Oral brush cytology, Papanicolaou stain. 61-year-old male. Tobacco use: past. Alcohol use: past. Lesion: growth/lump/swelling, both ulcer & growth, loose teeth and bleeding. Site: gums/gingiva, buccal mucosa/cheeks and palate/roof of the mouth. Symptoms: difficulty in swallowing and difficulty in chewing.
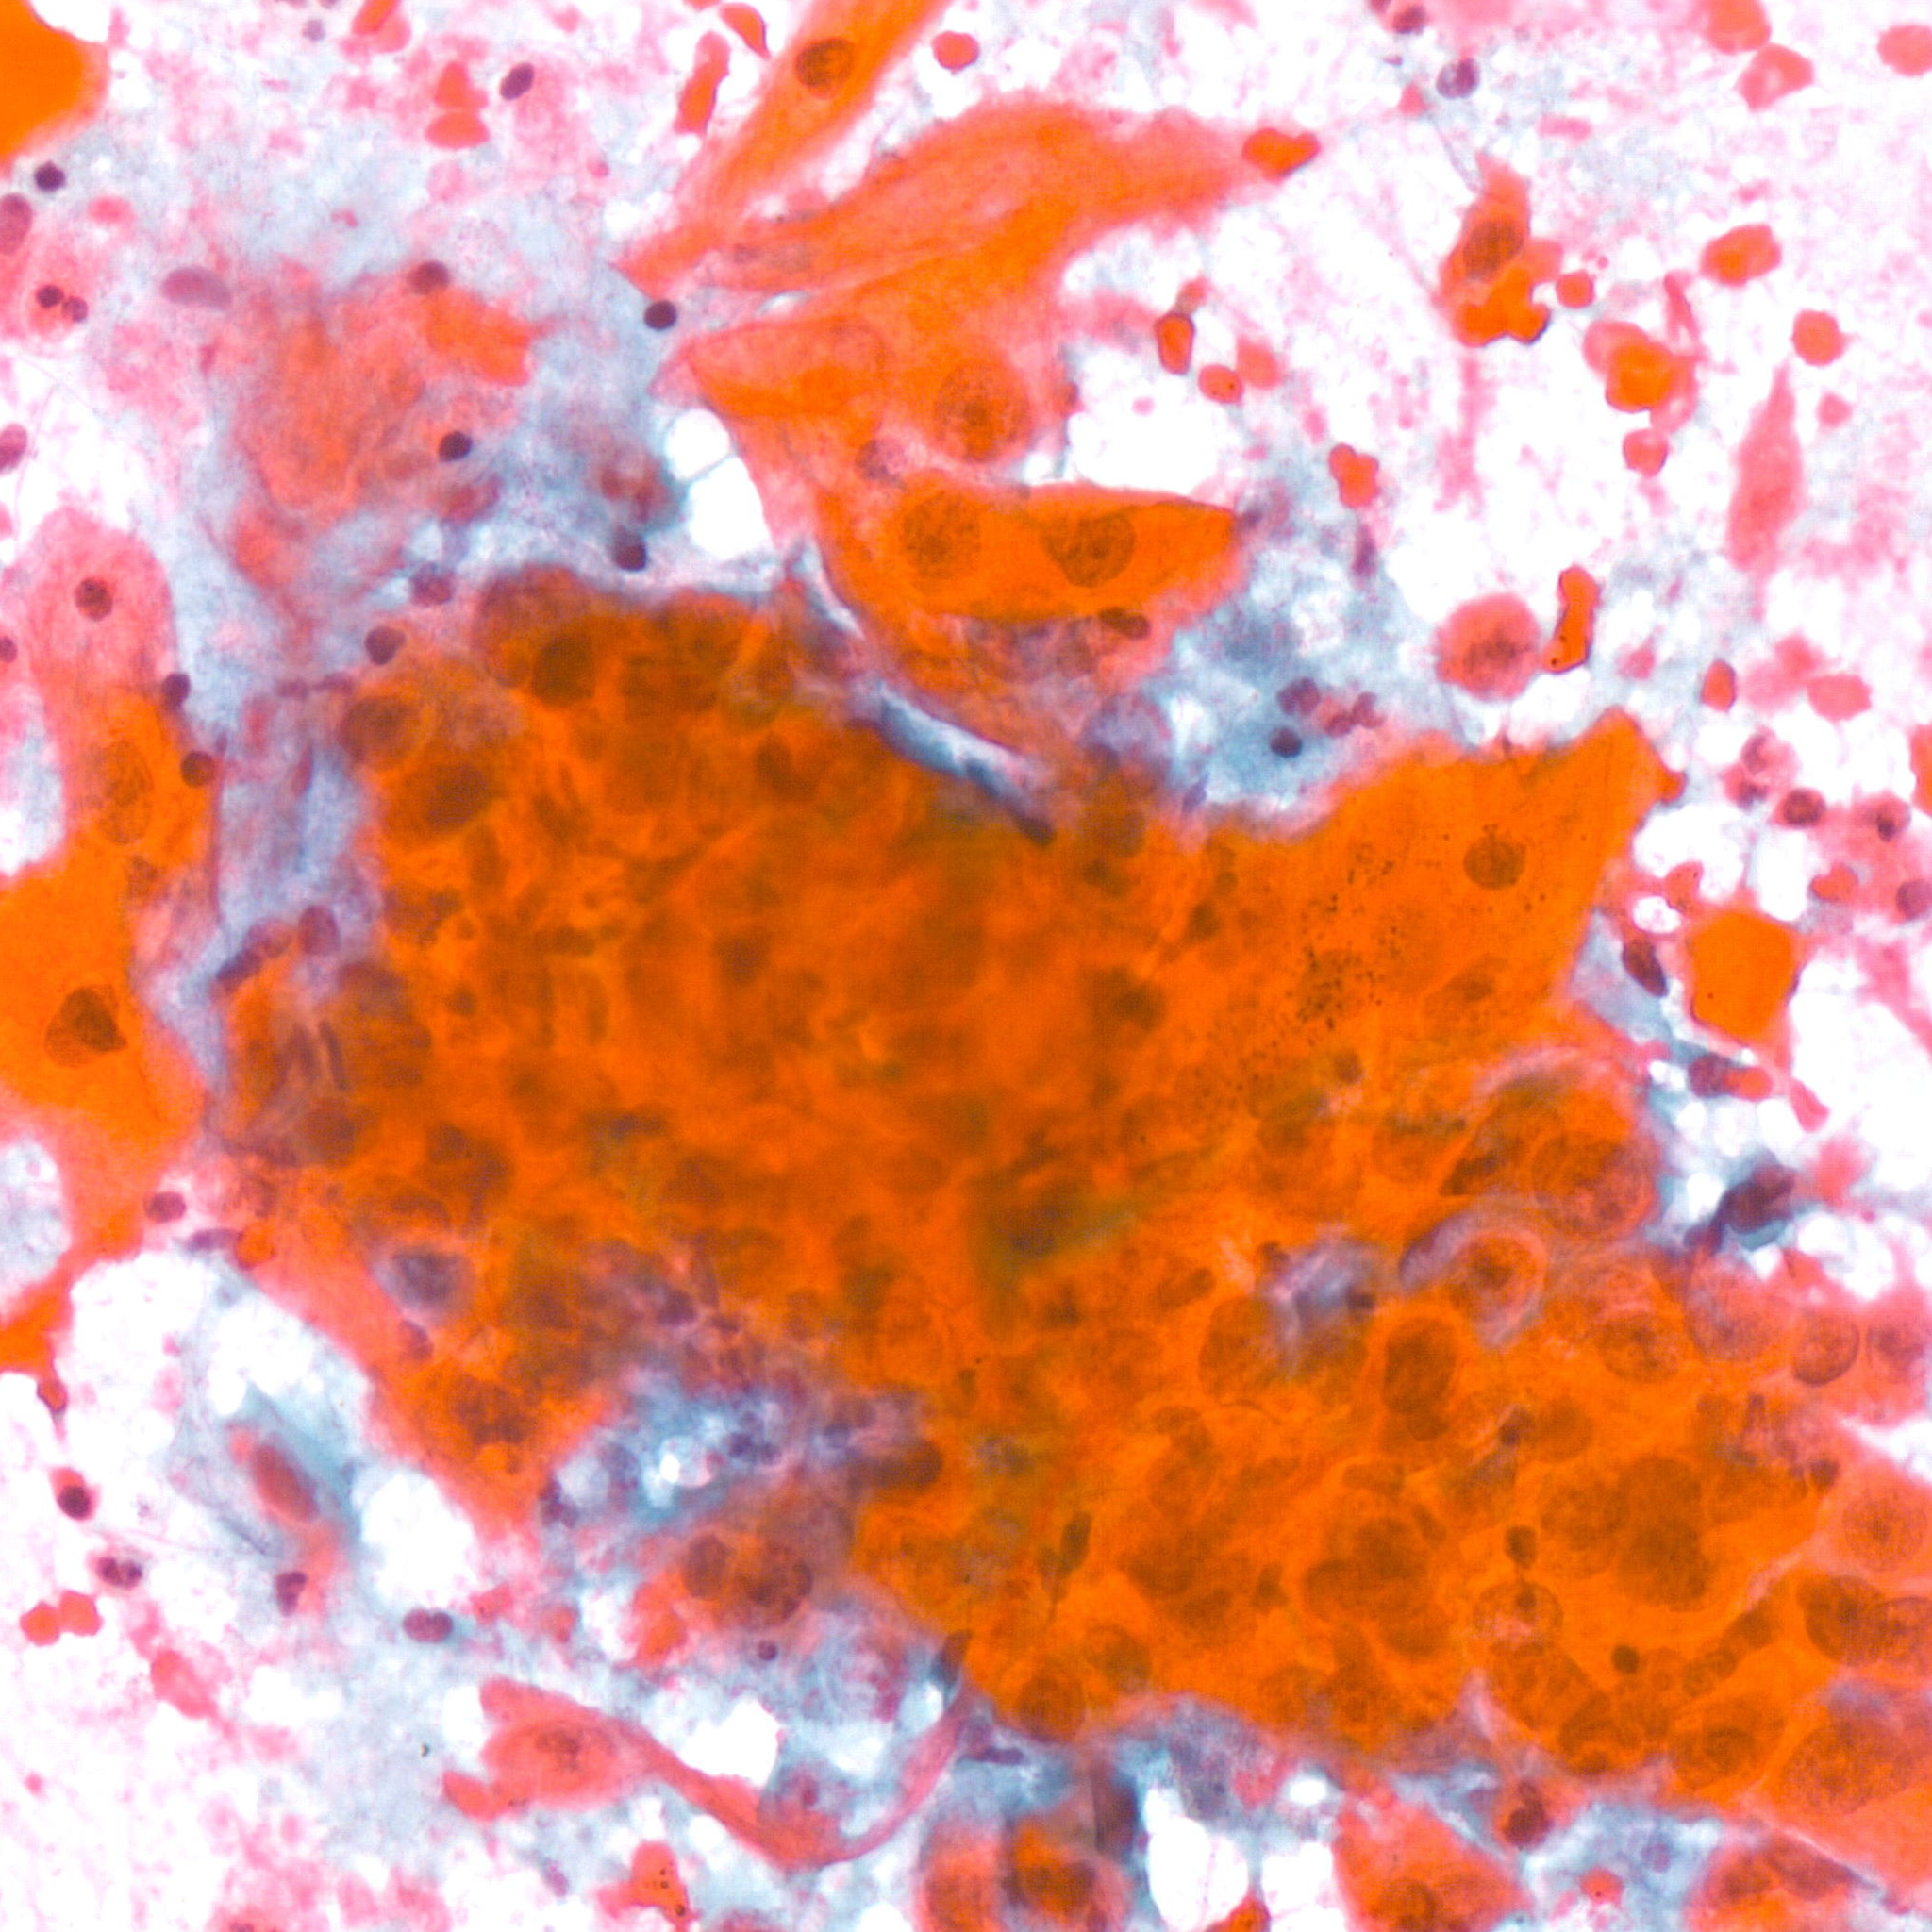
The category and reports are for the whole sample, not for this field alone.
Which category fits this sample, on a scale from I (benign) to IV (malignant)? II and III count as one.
Category IV: malignant cells with marked atypia.
Original report on the patient: Squamous cell carcinoma.
Later read of this slide: Malignant and atypia cells are seen; SCC.
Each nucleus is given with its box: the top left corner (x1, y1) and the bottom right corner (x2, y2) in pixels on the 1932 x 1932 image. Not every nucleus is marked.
Nuclei: x1=792, y1=38, x2=856, y2=98; x1=934, y1=357, x2=1025, y2=469; x1=1040, y1=518, x2=1137, y2=587; x1=535, y1=631, x2=599, y2=710; x1=339, y1=699, x2=425, y2=768; x1=380, y1=762, x2=491, y2=850; x1=1465, y1=835, x2=1527, y2=887; x1=382, y1=883, x2=459, y2=948; x1=1088, y1=970, x2=1168, y2=1049; x1=48, y1=989, x2=124, y2=1068; x1=1442, y1=1109, x2=1553, y2=1194; x1=1533, y1=1139, x2=1645, y2=1233; x1=1430, y1=1211, x2=1545, y2=1322; x1=1541, y1=1238, x2=1680, y2=1345; x1=1689, y1=1260, x2=1774, y2=1363; x1=1791, y1=1315, x2=1857, y2=1383; x1=850, y1=1439, x2=950, y2=1502; x1=1844, y1=1487, x2=1923, y2=1570; x1=679, y1=1535, x2=733, y2=1600; x1=734, y1=1547, x2=817, y2=1625; x1=1469, y1=1581, x2=1558, y2=1650; x1=1805, y1=1577, x2=1890, y2=1663; x1=1483, y1=1651, x2=1601, y2=1727; x1=1011, y1=1663, x2=1084, y2=1748